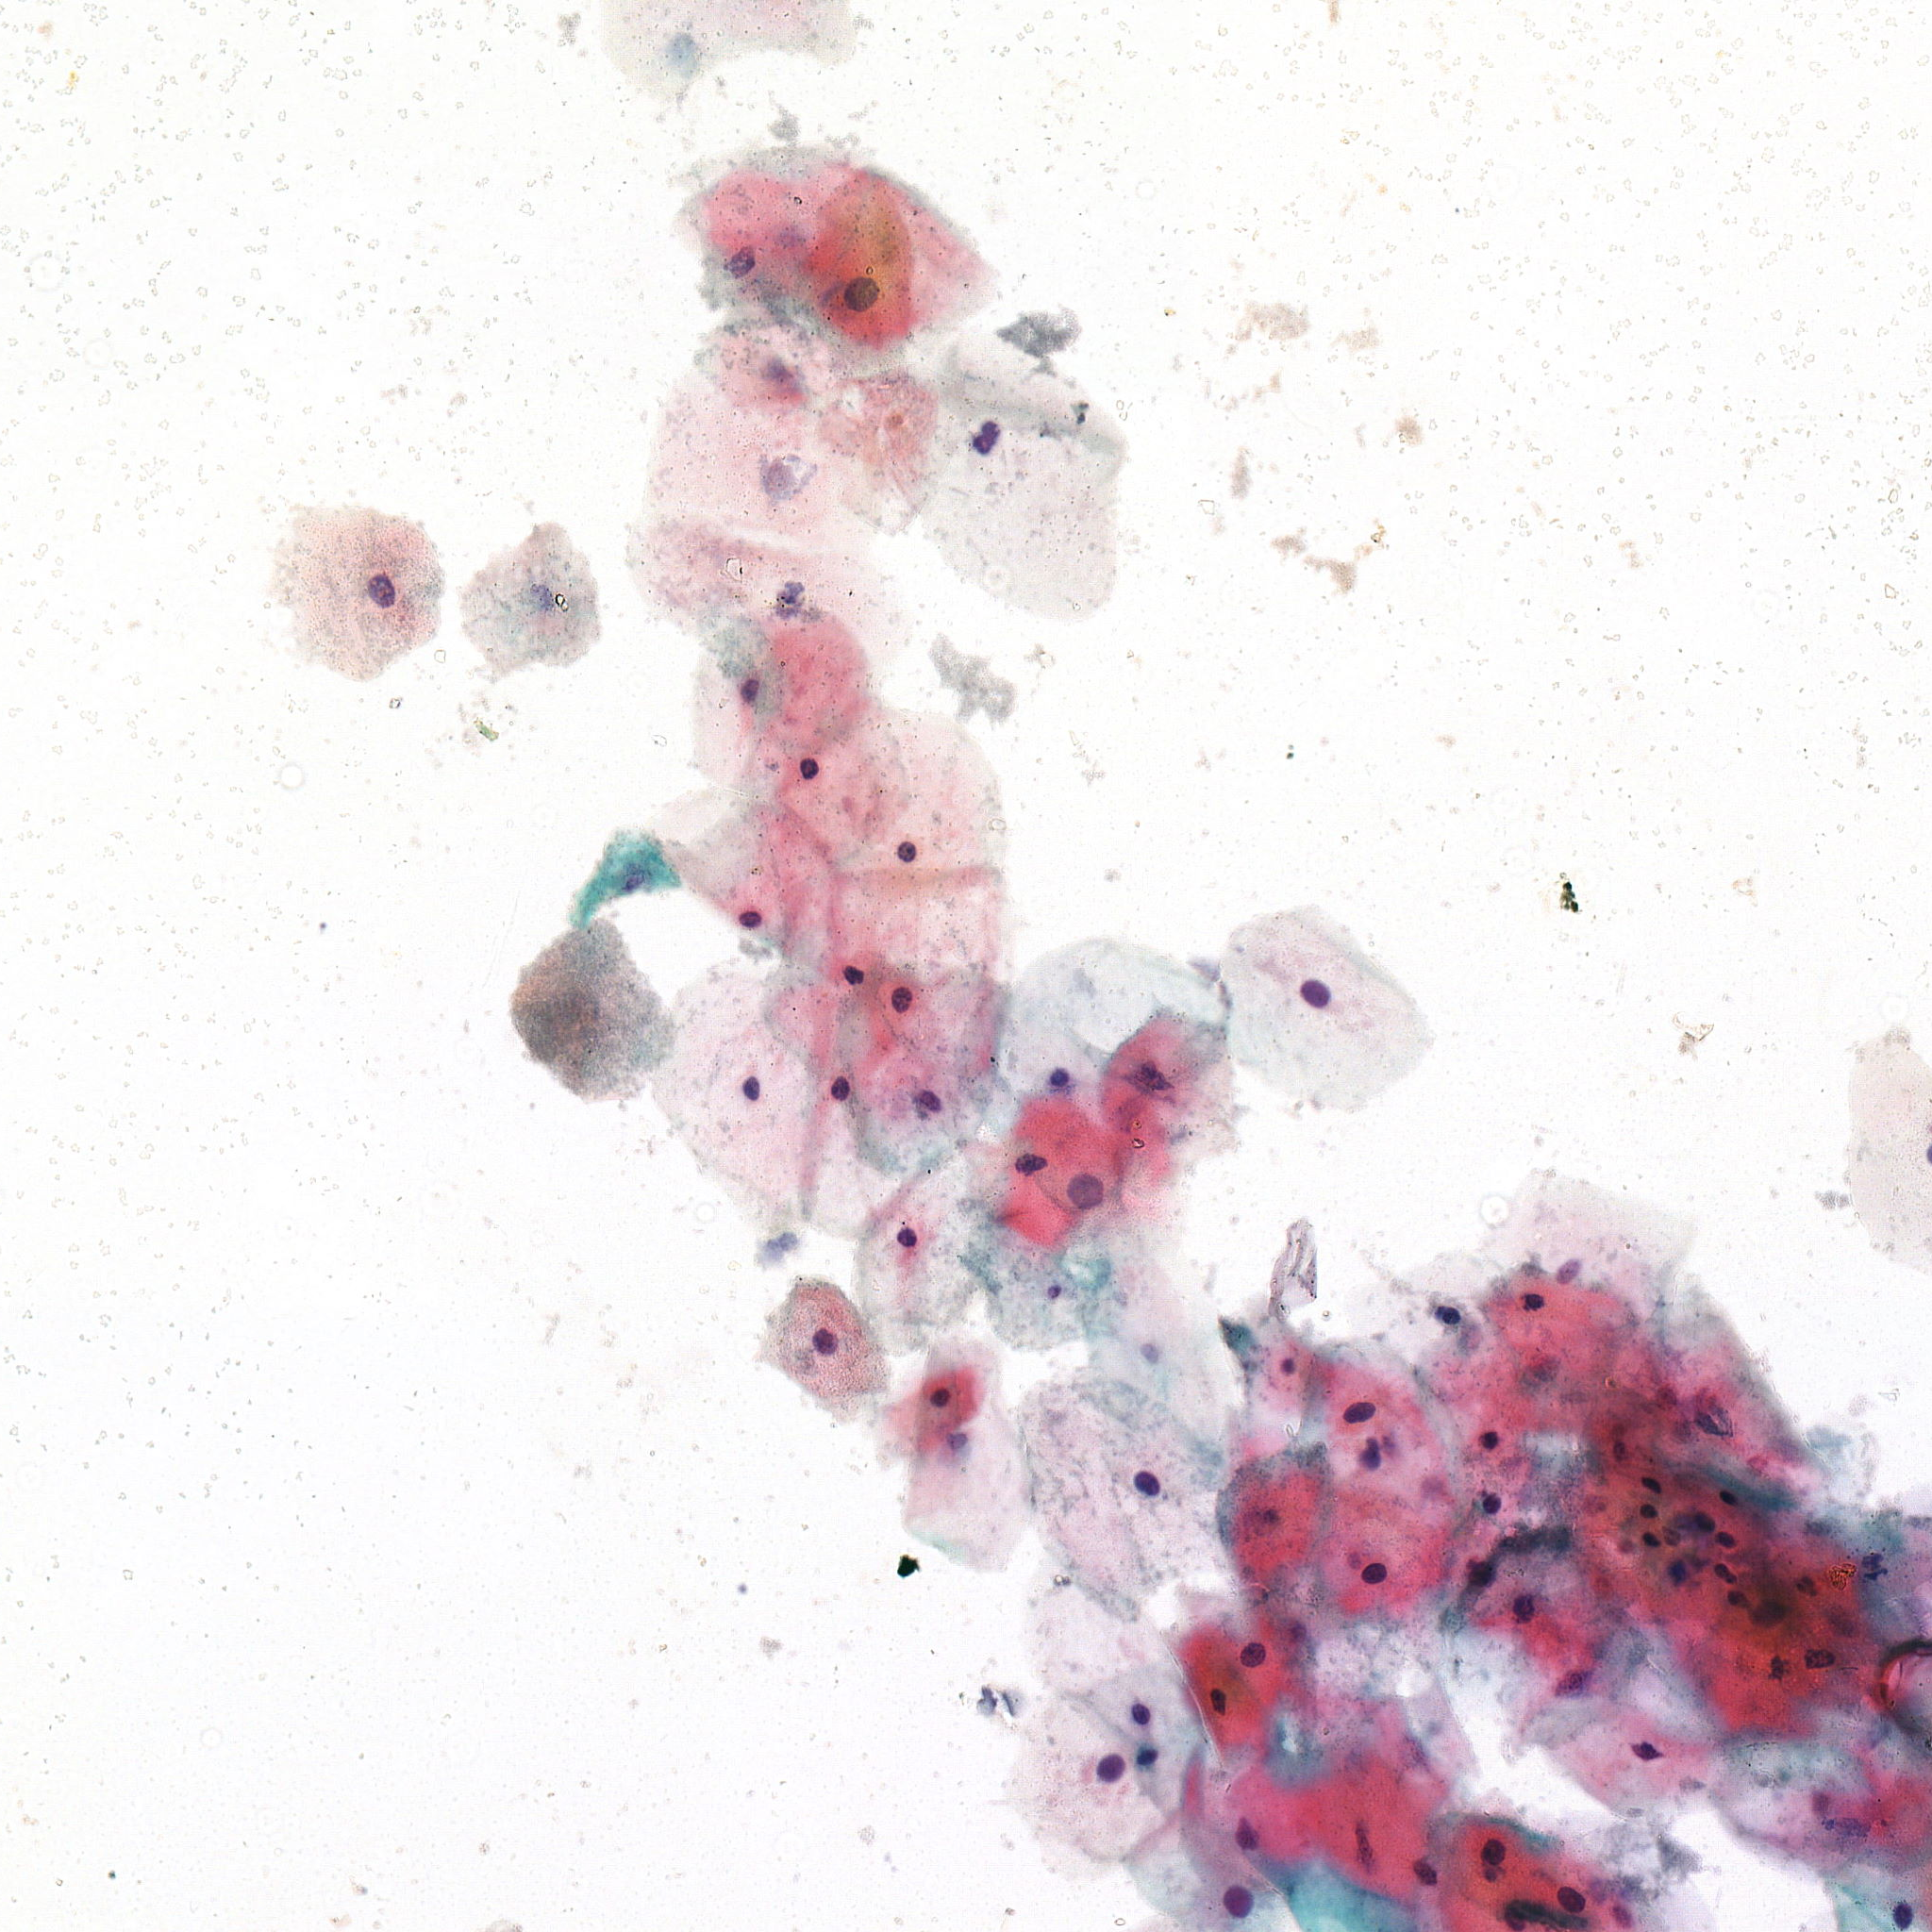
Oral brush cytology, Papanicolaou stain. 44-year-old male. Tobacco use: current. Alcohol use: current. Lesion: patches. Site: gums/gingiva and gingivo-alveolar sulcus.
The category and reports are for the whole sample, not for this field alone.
The sample was graded category I on a scale from I to IV: benign squamous cells without atypia.
Original report on the patient: Absence of atypical or abnormal cells.
Later read of this slide: Normal.
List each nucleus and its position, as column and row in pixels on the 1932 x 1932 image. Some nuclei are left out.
Nuclei: column 740, row 261; column 864, row 294; column 986, row 438; column 381, row 591; column 750, row 691; column 809, row 768; column 906, row 851; column 750, row 920; column 854, row 974; column 1315, row 994; column 901, row 1000; column 1155, row 1076; column 1058, row 1078; column 840, row 1089; column 751, row 1089; column 930, row 1102; column 1031, row 1165; column 1086, row 1192; column 907, row 1237; column 1568, row 1272; column 1533, row 1303; column 1448, row 1315; column 824, row 1341; column 1149, row 1353; column 1287, row 1367; column 941, row 1398; column 1359, row 1413; column 1489, row 1440; column 1372, row 1454; column 1146, row 1483; column 1492, row 1505; column 1678, row 1573; column 1374, row 1574; column 1525, row 1609; column 1769, row 1614; column 1253, row 1655; column 1820, row 1659; column 1576, row 1683; column 1218, row 1703; column 1140, row 1715; column 1646, row 1751; column 1146, row 1756; column 1111, row 1768; column 1248, row 1834; column 1494, row 1852; column 1425, row 1874; column 1572, row 1899; column 1240, row 1902; column 1903, row 1916